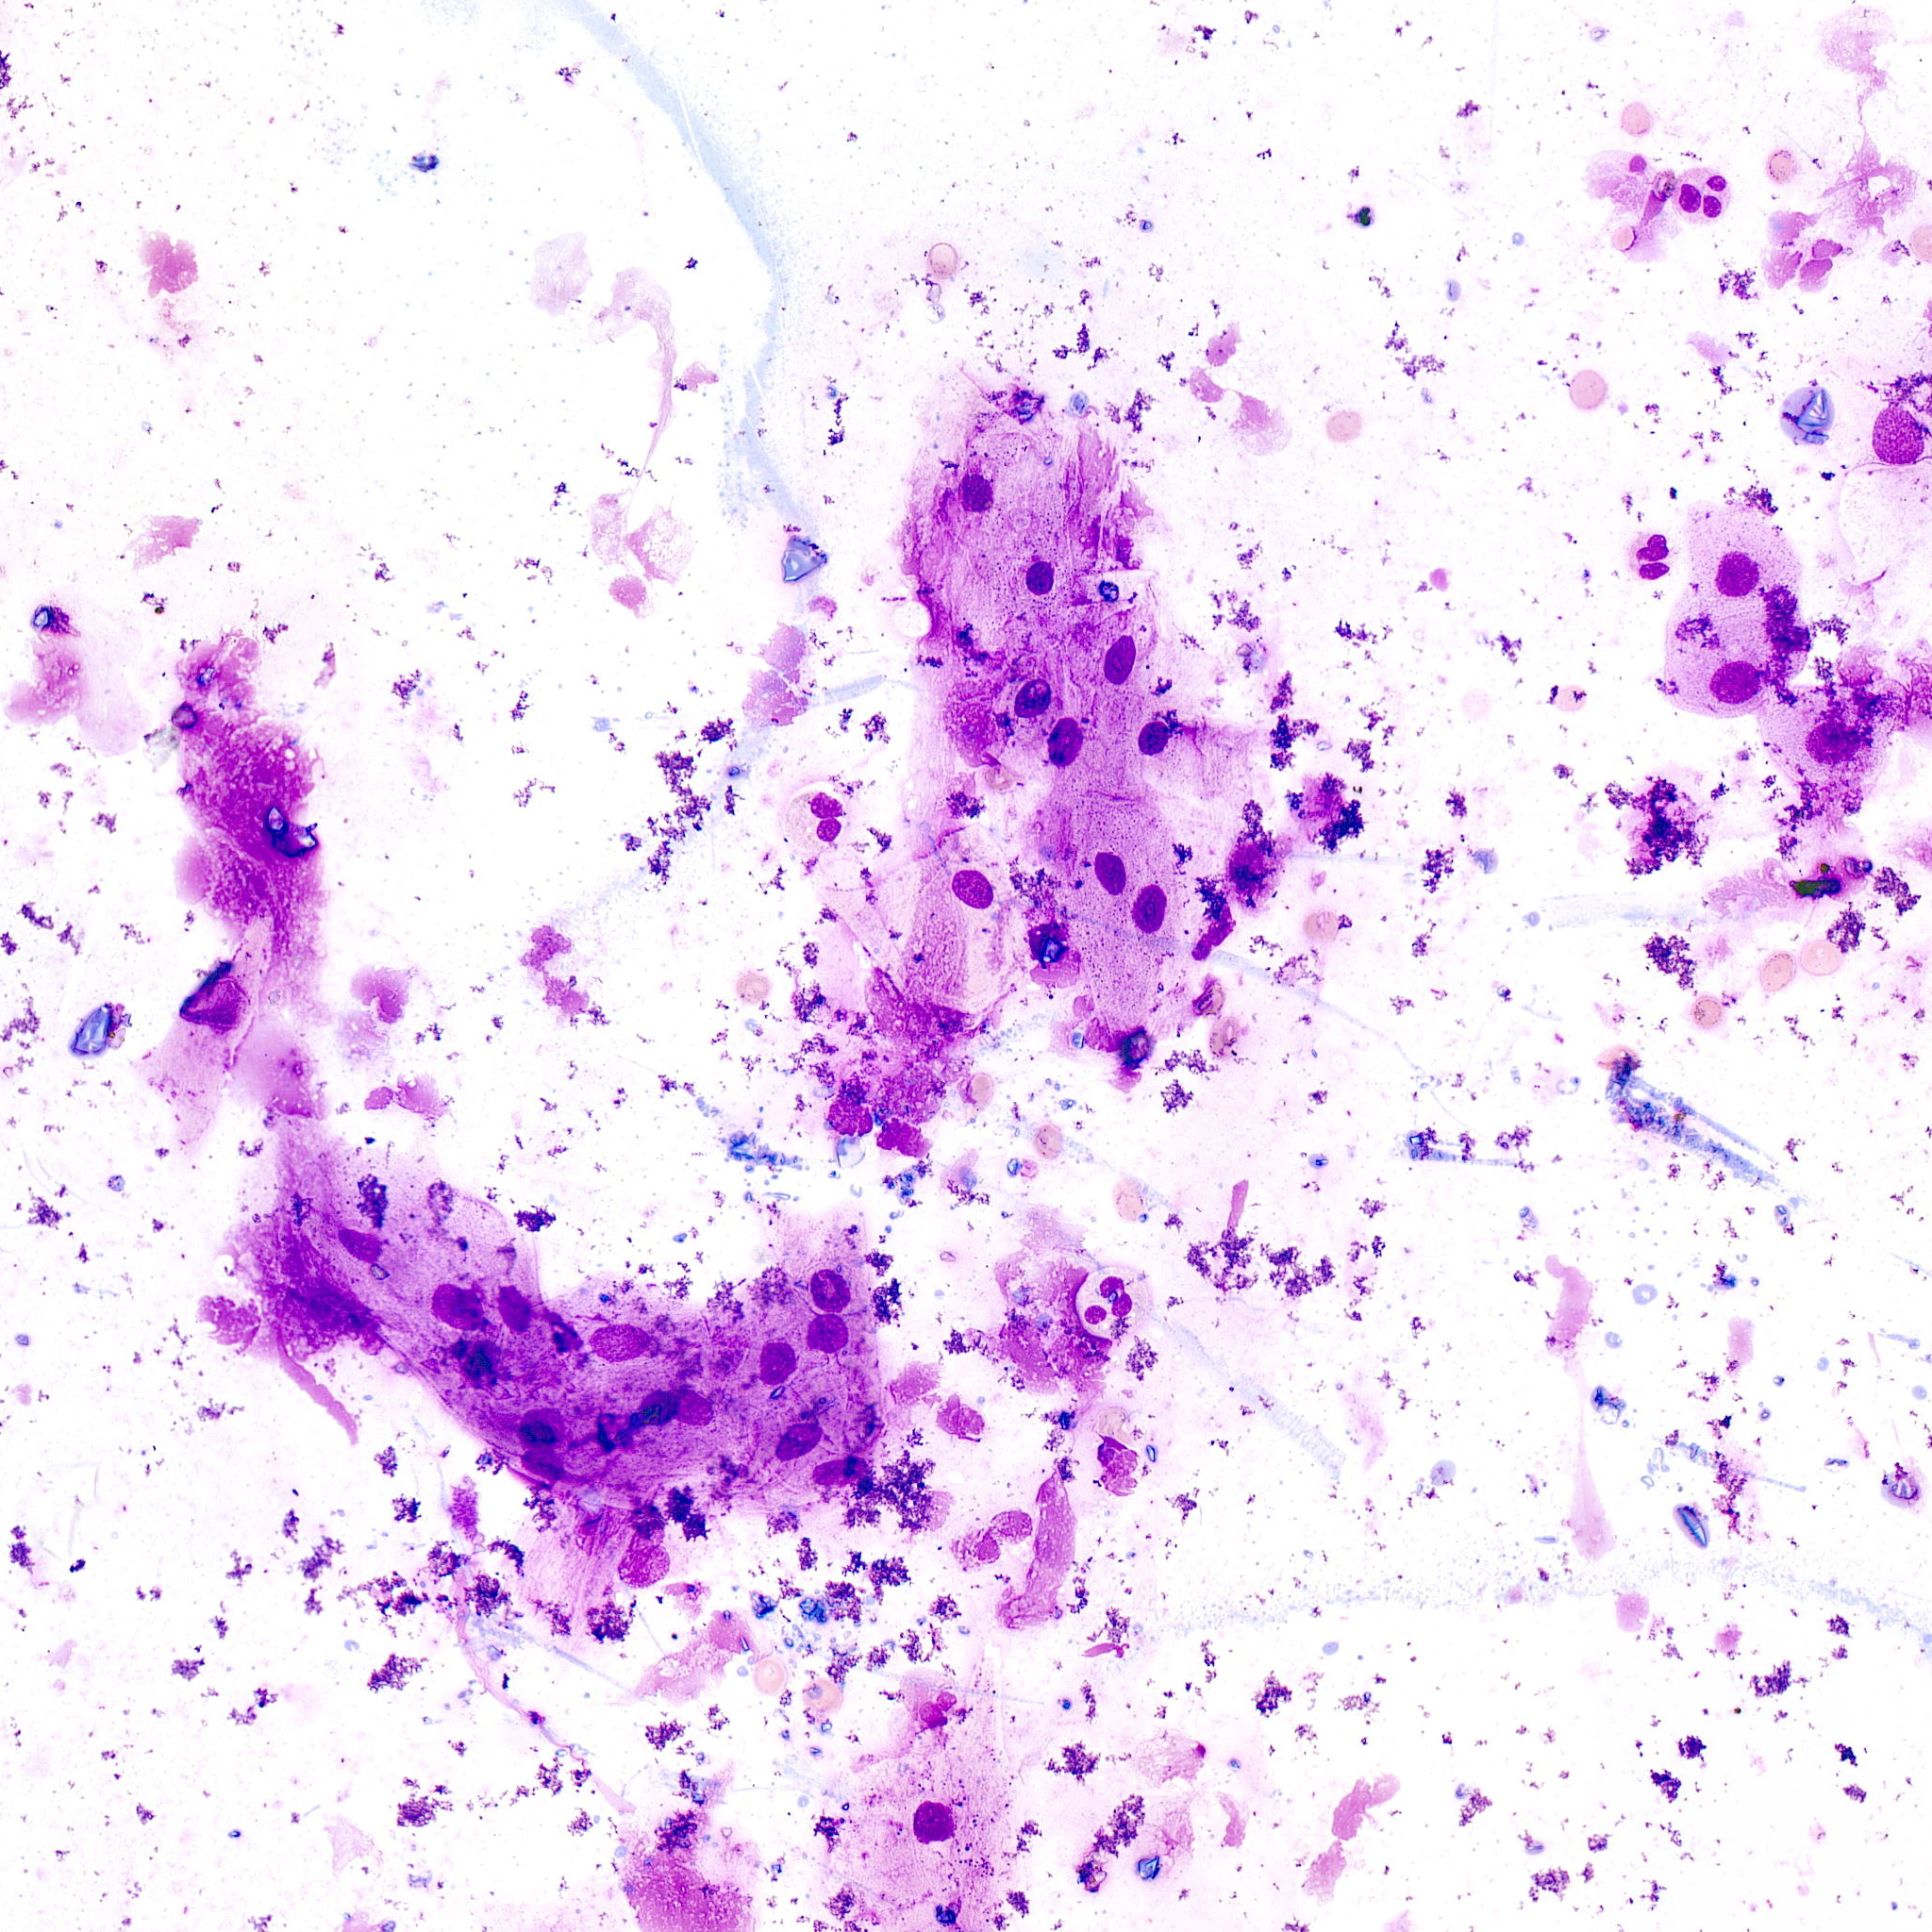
Cells brushed from the oral mucosa, May-Grünwald-Giemsa stain.
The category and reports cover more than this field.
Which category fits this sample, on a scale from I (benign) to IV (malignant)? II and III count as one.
Category IV: malignant cells.
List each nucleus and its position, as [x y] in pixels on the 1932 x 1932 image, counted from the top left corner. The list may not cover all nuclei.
Nuclei: [978 493]; [1737 575]; [1039 577]; [1119 659]; [1735 683]; [1033 699]; [1156 736]; [1835 741]; [1066 741]; [1109 873]; [973 889]; [1149 908]; [360 1245]; [829 1291]; [459 1307]; [514 1308]; [827 1333]; [620 1343]; [778 1363]; [696 1408]; [799 1441]; [542 1464]; [934 1821]
Original report on the patient: Squamous cell carcinoma with chronic ulceration and acute chronic inflammation.
Later read of this slide: Malignant cells, high N/C ratio; SCC.